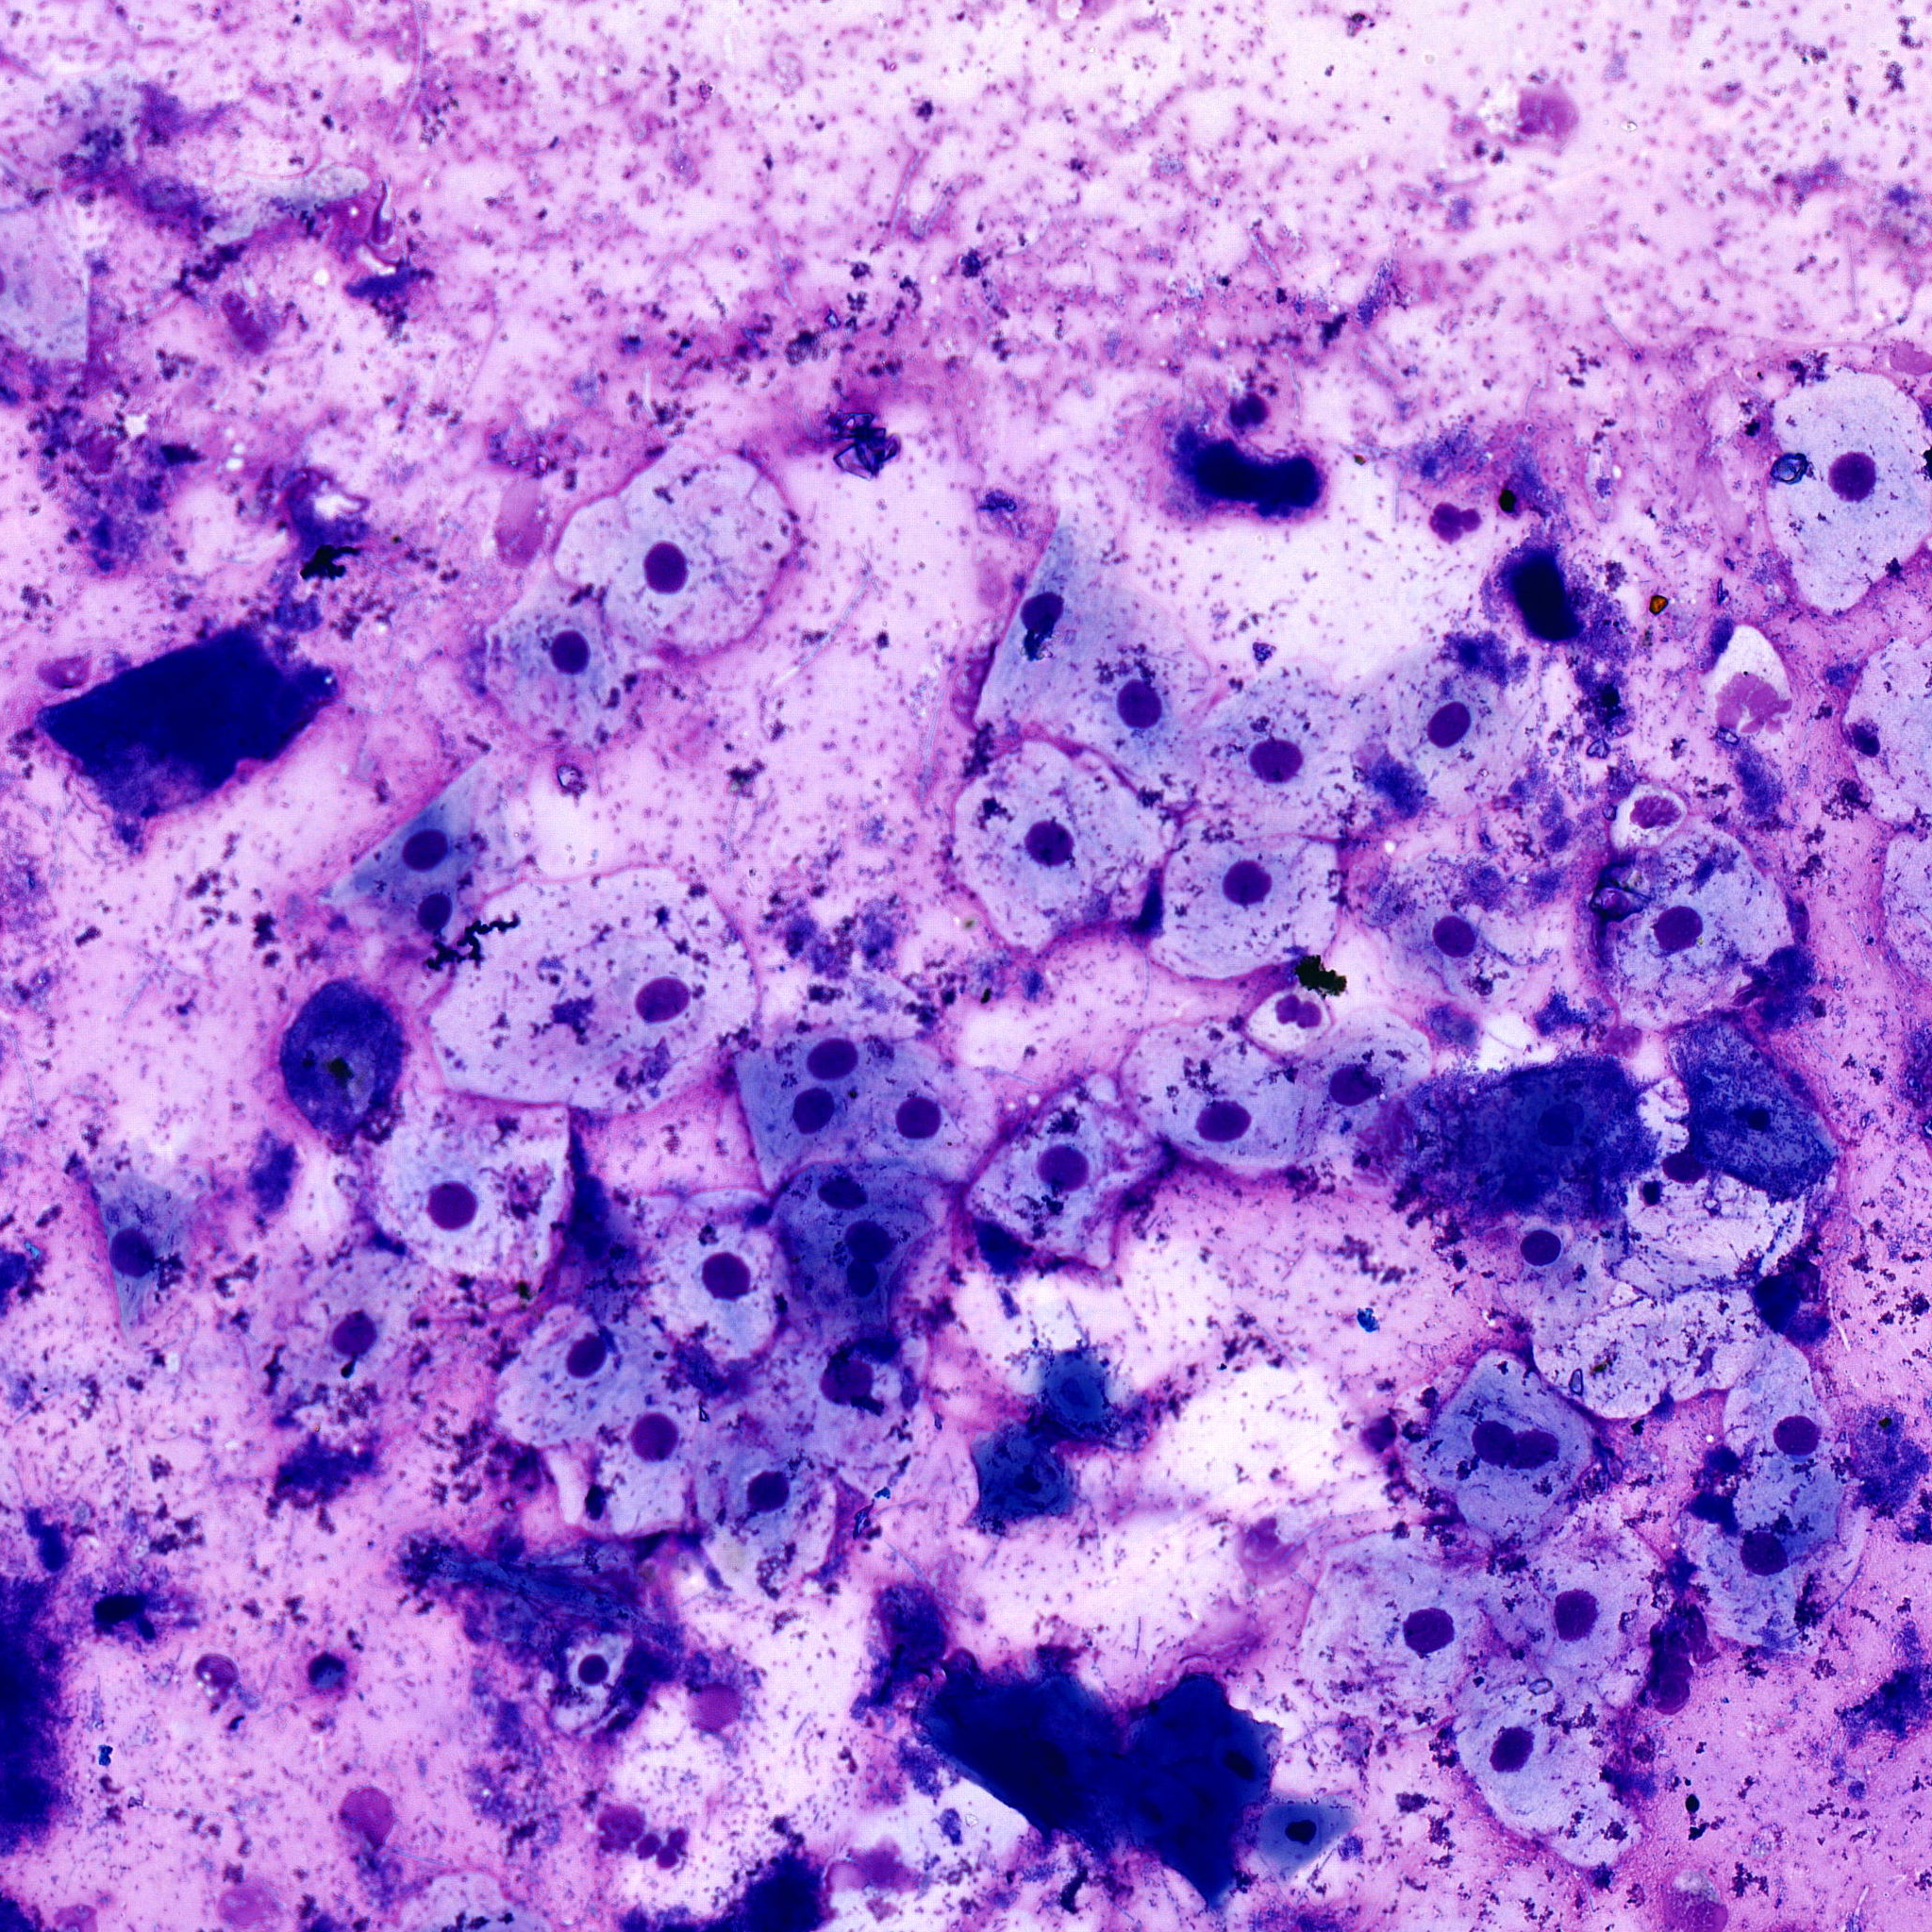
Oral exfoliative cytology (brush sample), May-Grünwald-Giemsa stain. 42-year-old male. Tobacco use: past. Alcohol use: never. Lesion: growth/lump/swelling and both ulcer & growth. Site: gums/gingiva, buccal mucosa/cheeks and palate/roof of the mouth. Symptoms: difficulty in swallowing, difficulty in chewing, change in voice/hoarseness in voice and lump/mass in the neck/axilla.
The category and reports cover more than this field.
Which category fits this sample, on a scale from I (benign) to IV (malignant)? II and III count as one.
Category II or III: changes from mild to suspicious, short of a definite malignant diagnosis.
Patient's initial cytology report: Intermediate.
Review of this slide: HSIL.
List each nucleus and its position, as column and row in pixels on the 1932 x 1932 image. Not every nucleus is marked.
Nuclei: column 246, row 322; column 1851, row 477; column 666, row 569; column 1041, row 611; column 570, row 653; column 1140, row 704; column 1449, row 725; column 1275, row 761; column 1049, row 843; column 425, row 850; column 1248, row 882; column 1679, row 928; column 1453, row 936; column 662, row 1000; column 833, row 1060; column 1356, row 1085; column 814, row 1110; column 917, row 1118; column 1758, row 1119; column 1224, row 1122; column 1556, row 1130; column 1474, row 1148; column 1063, row 1169; column 843, row 1194; column 452, row 1206; column 868, row 1241; column 1541, row 1248; column 132, row 1252; column 725, row 1276; column 861, row 1277; column 355, row 1335; column 585, row 1356; column 847, row 1383; column 1073, row 1392; column 1797, row 1435; column 653, row 1436; column 1495, row 1444; column 1534, row 1449; column 1028, row 1483; column 767, row 1491; column 1765, row 1555; column 1575, row 1615; column 1428, row 1631; column 594, row 1669; column 1512, row 1749; column 1052, row 1759; column 1238, row 1765; column 1301, row 1833